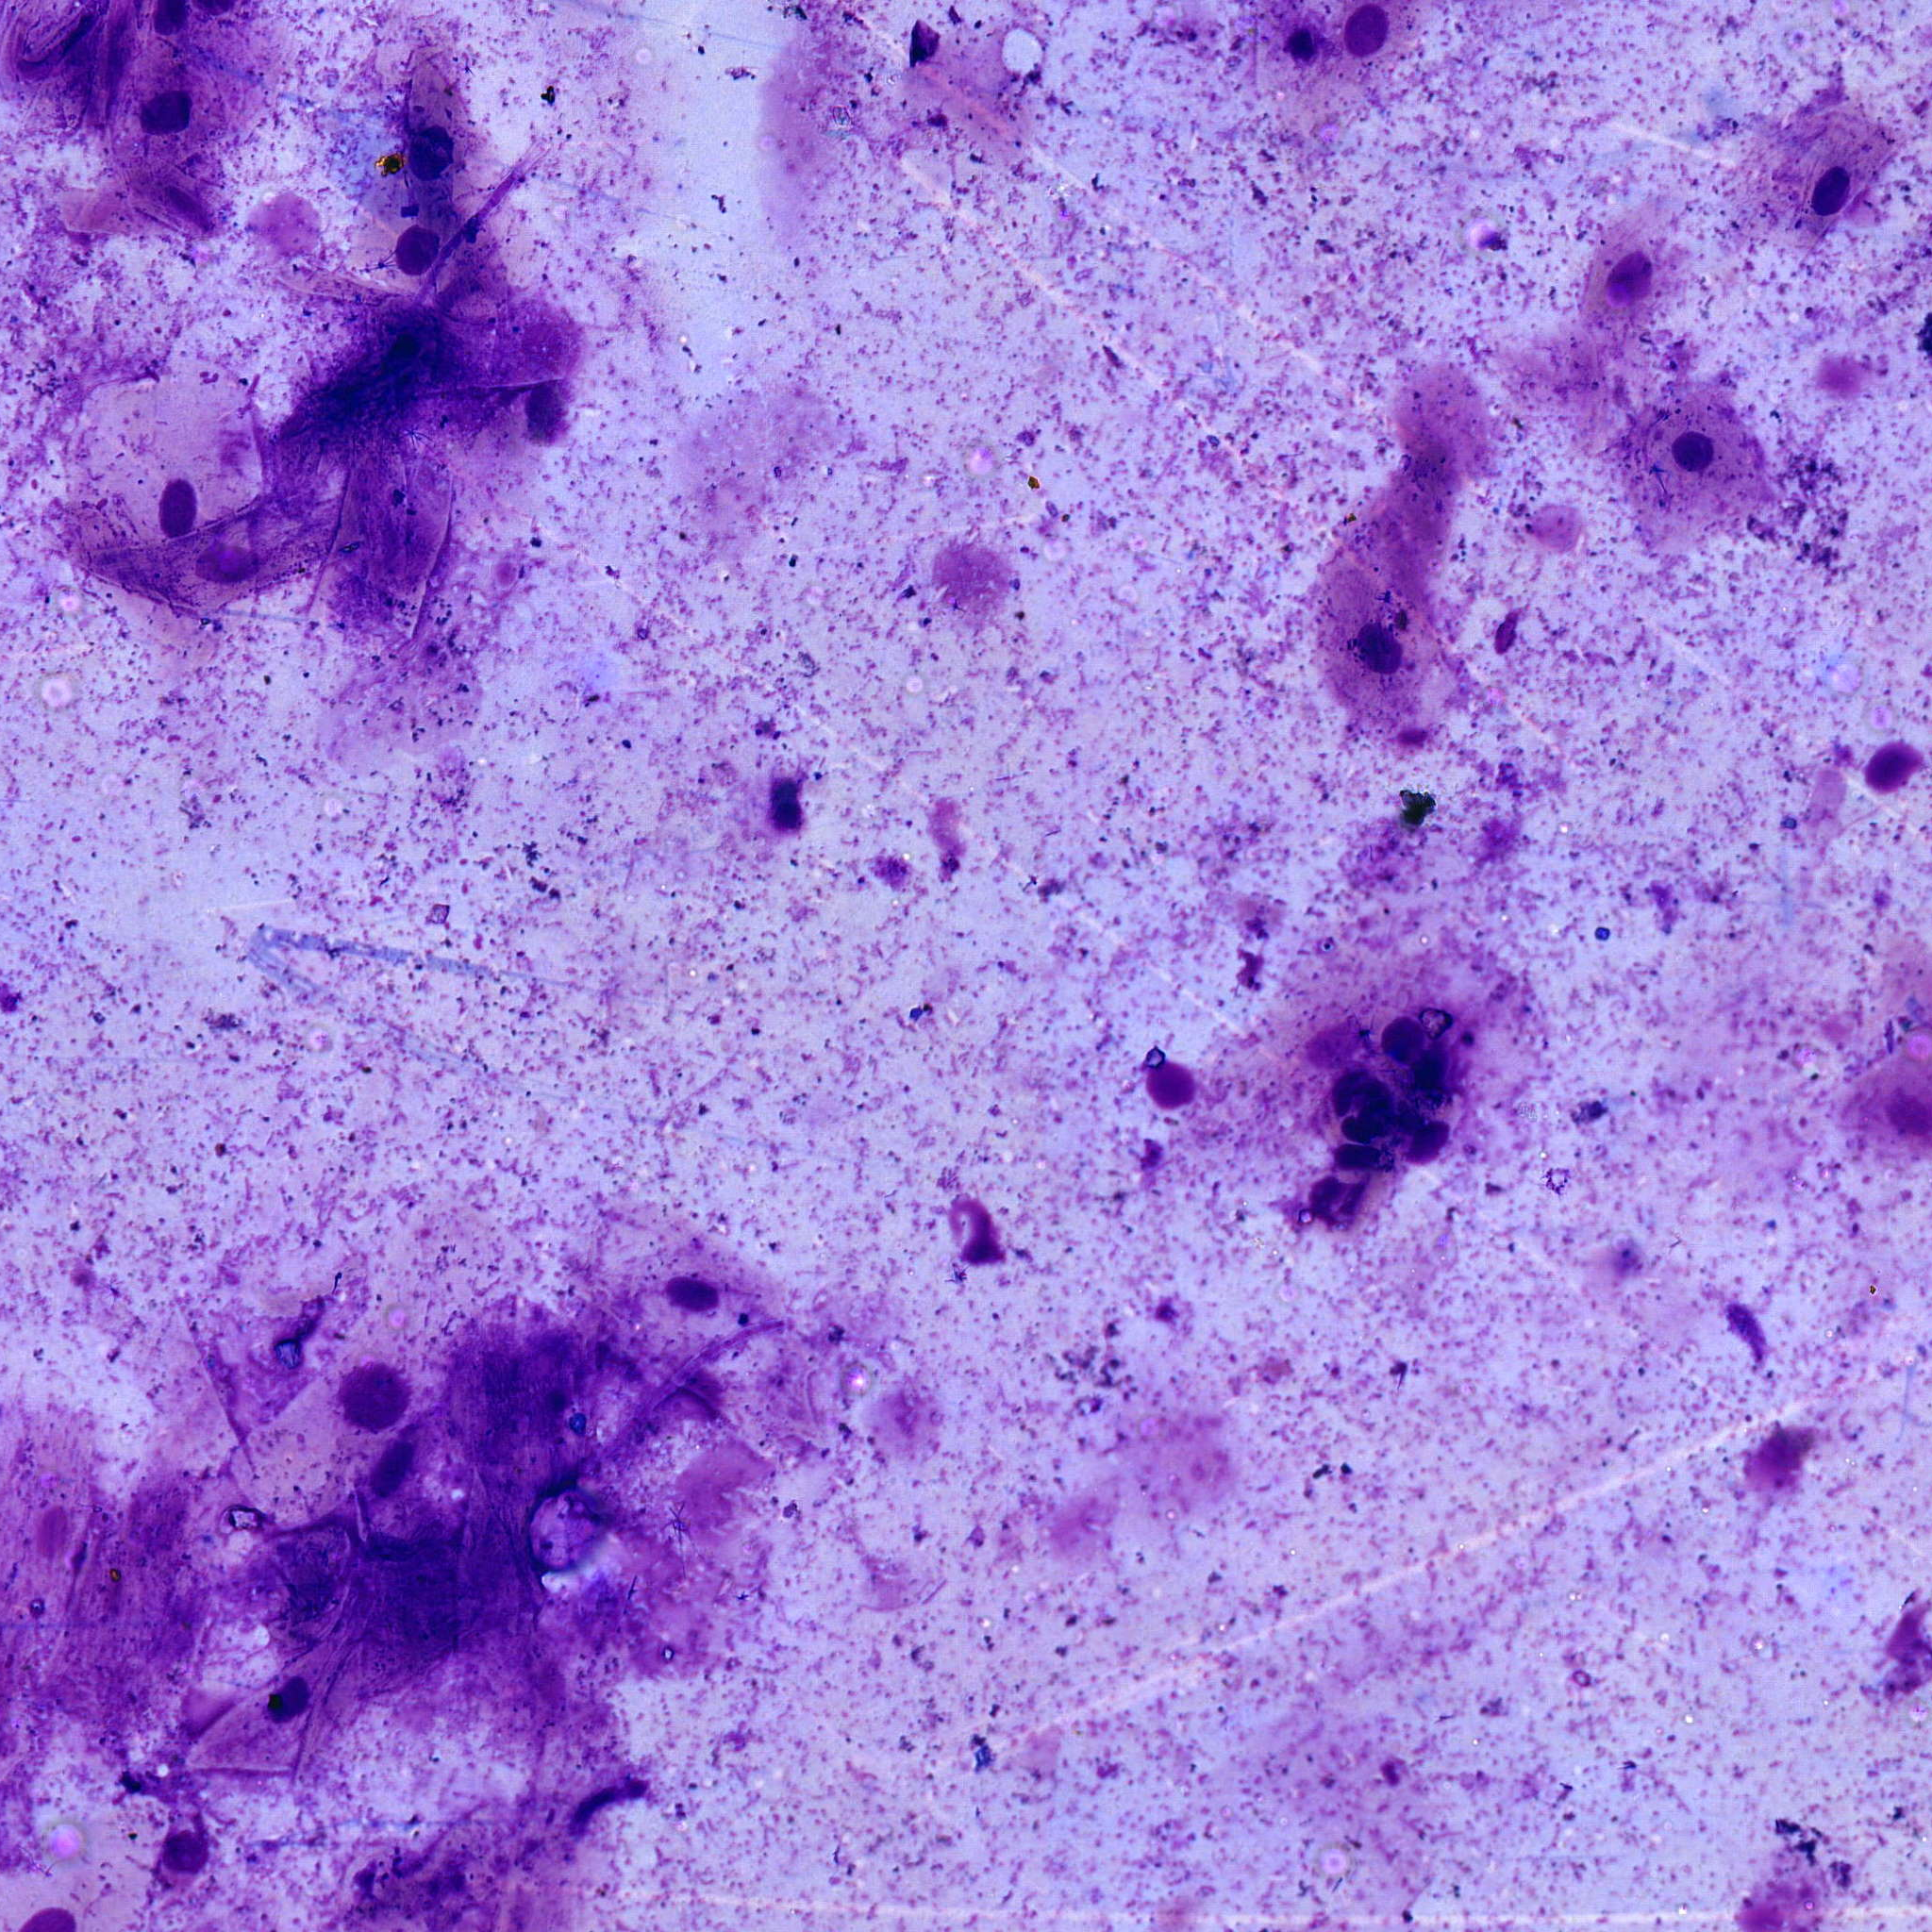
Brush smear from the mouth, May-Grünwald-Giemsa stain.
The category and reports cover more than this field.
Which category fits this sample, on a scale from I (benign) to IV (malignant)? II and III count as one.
Category IV: malignant cells with marked atypia.
Patient's initial cytology report: Squamous cell carcinoma.
Review of this slide: Atypical cells; SCC.
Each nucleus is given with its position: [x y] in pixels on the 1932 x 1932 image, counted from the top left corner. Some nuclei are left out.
Nuclei: [170 17]; [1366 30]; [166 114]; [432 154]; [1831 190]; [417 249]; [1627 279]; [545 410]; [1692 451]; [178 508]; [1381 648]; [1403 1040]; [1333 1045]; [694 1295]; [53 1530]; [288 1699]; [186 1853]; [47 1920]